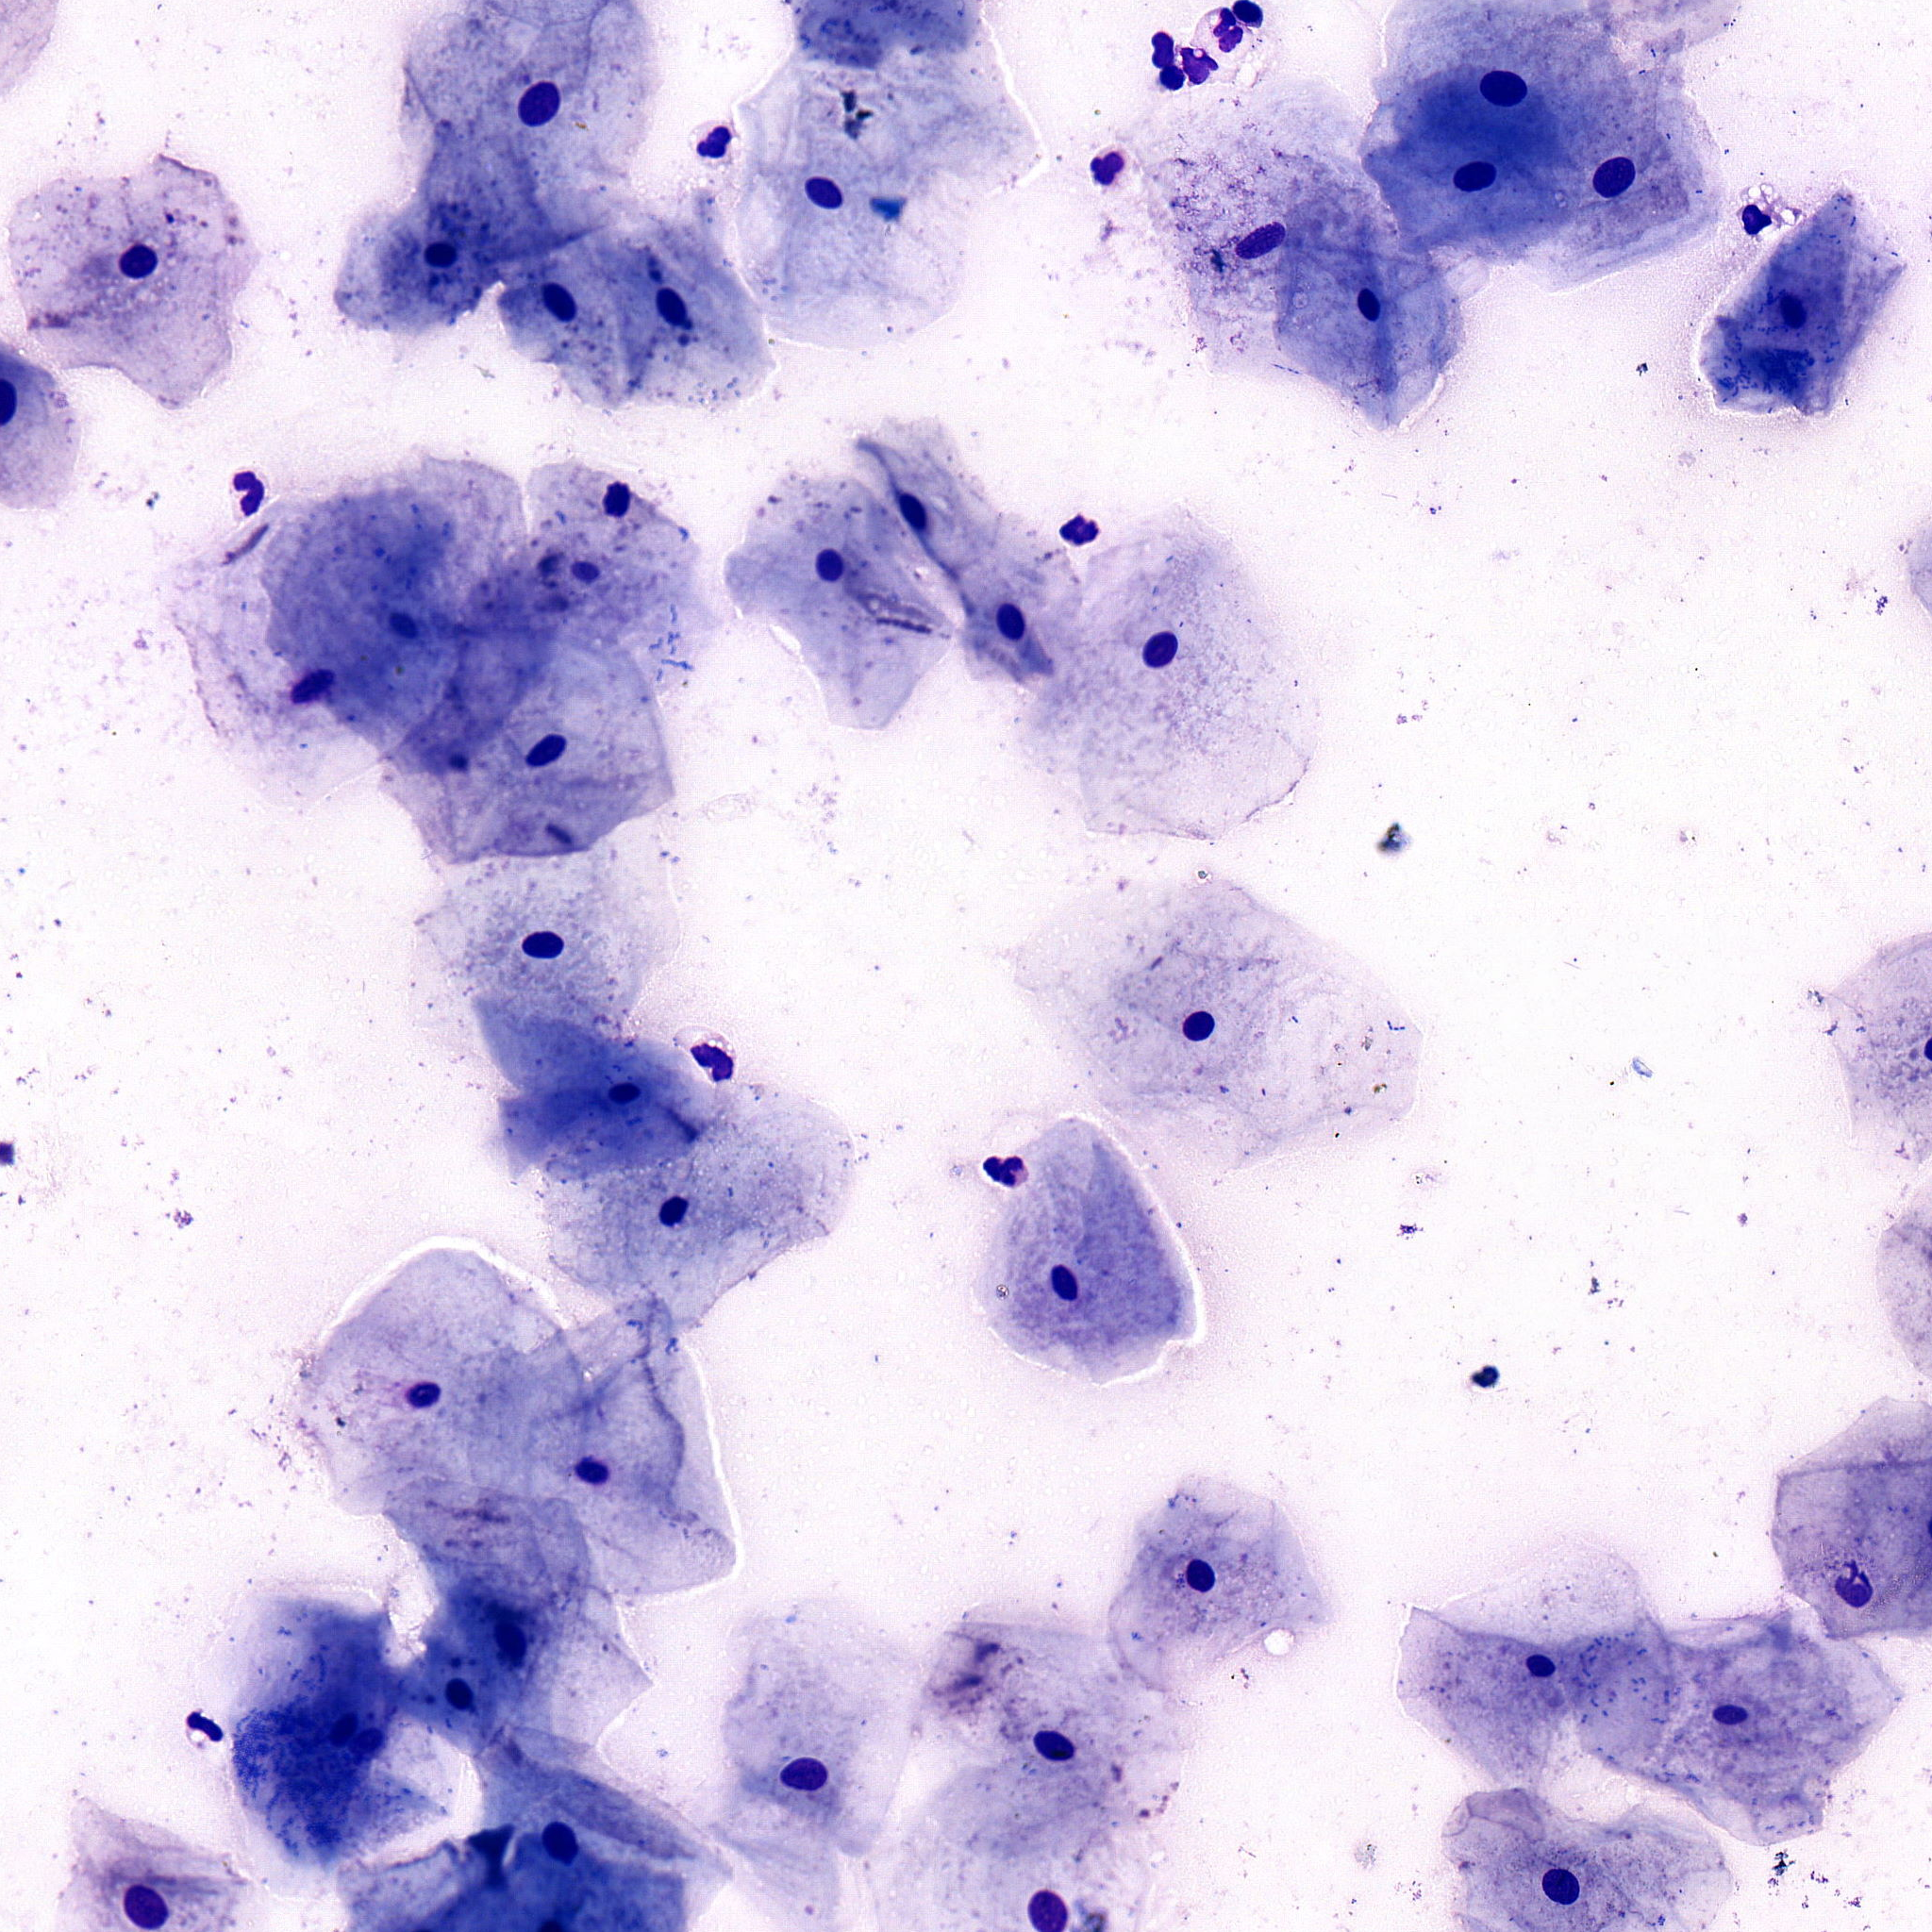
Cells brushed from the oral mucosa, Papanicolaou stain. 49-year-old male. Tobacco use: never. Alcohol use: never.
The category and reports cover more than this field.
The sample was graded category I on a scale from I to IV: normal or benign squamous epithelial cells, no cytological atypia.
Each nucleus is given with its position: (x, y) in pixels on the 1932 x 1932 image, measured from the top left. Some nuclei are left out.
Nuclei: (1504, 88); (540, 105); (1475, 176); (1614, 179); (824, 193); (1259, 241); (441, 254); (138, 261); (560, 301); (1368, 304); (672, 306); (1792, 311); (912, 511); (830, 565); (585, 572); (1010, 623); (404, 626); (1160, 649); (311, 688); (547, 751); (542, 945); (1199, 1027); (625, 1092); (673, 1211); (1064, 1282); (424, 1396); (592, 1471); (1200, 1575); (1854, 1591); (510, 1644); (1541, 1666); (460, 1694); (1730, 1715); (343, 1731); (366, 1740); (1055, 1746); (803, 1774); (559, 1843); (1562, 1886); (146, 1907); (1047, 1910)
Patient's initial cytology report: Normal.
Review of this slide: NILM.